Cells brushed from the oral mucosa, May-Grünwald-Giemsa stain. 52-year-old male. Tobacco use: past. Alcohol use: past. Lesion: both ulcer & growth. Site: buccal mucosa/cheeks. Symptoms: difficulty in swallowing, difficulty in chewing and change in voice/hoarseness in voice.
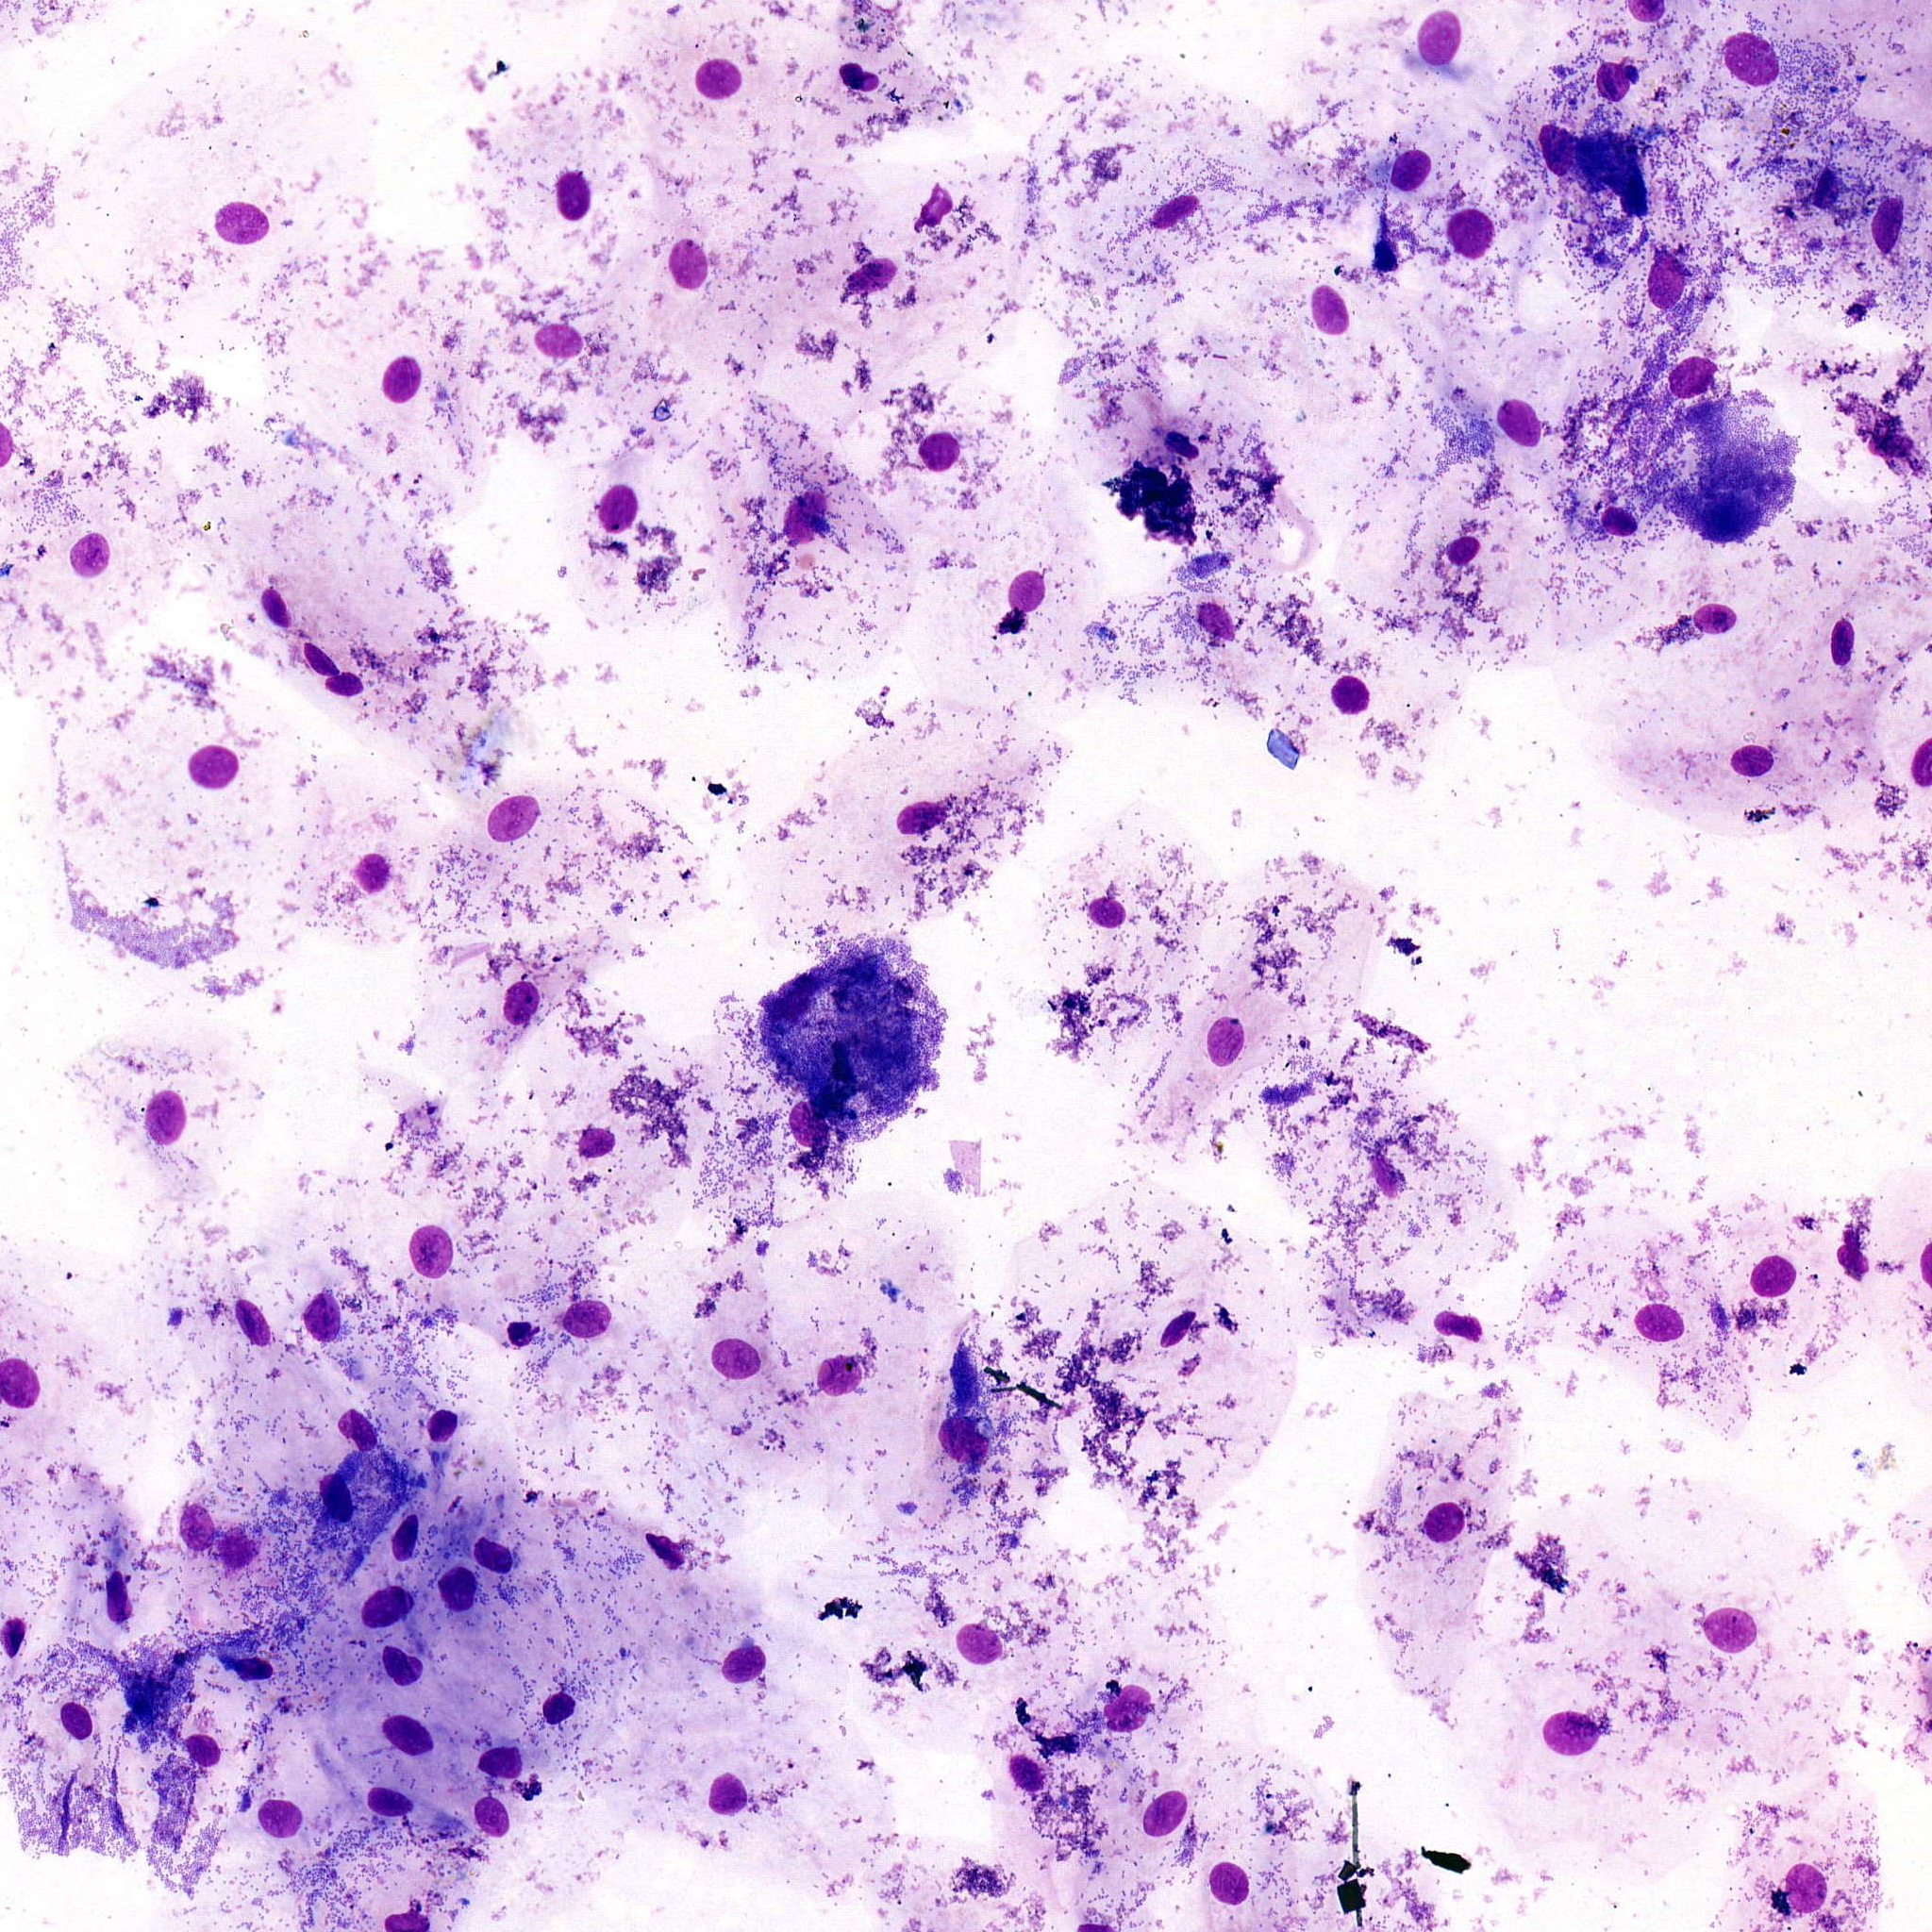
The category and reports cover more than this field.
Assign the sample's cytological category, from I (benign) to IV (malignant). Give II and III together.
Category I: benign squamous cells without atypia.
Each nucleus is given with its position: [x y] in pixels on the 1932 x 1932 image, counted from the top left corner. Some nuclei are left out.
Nuclei: [1646 11]; [1439 37]; [1750 58]; [717 78]; [1613 82]; [1557 150]; [1411 170]; [572 195]; [1175 211]; [242 224]; [1888 225]; [1470 233]; [688 263]; [871 275]; [1667 279]; [1330 309]; [558 340]; [1692 377]; [400 379]; [1519 422]; [939 451]; [616 509]; [805 518]; [1619 522]; [1461 550]; [89 554]; [1026 591]; [276 608]; [1714 618]; [1215 624]; [1842 642]; [1349 694]; [1752 760]; [1921 761]; [213 766]; [923 817]; [513 818]; [370 873]; [1107 913]; [521 1004]; [1225 1041]; [165 1116]; [596 1142]; [430 1252]; [1853 1260]; [1925 1265]; [1773 1276]; [321 1316]; [586 1318]; [252 1322]; [1658 1322]; [1457 1326]; [735 1358]; [839 1375]; [20 1383]; [442 1425]; [357 1430]; [336 1498]; [1444 1522]; [197 1526]; [405 1538]; [493 1555]; [458 1589]; [119 1597]; [387 1606]; [1729 1630]; [979 1641]; [743 1663]; [401 1666]; [1128 1707]; [558 1708]; [75 1720]; [1571 1732]; [407 1734]; [202 1750]; [500 1762]; [1026 1773]; [727 1794]; [390 1801]; [1164 1813]; [491 1816]; [280 1818]; [1229 1883]; [1806 1888]; [407 1921]
Patient's initial cytology report: Normal.
Review of this slide: Normal.